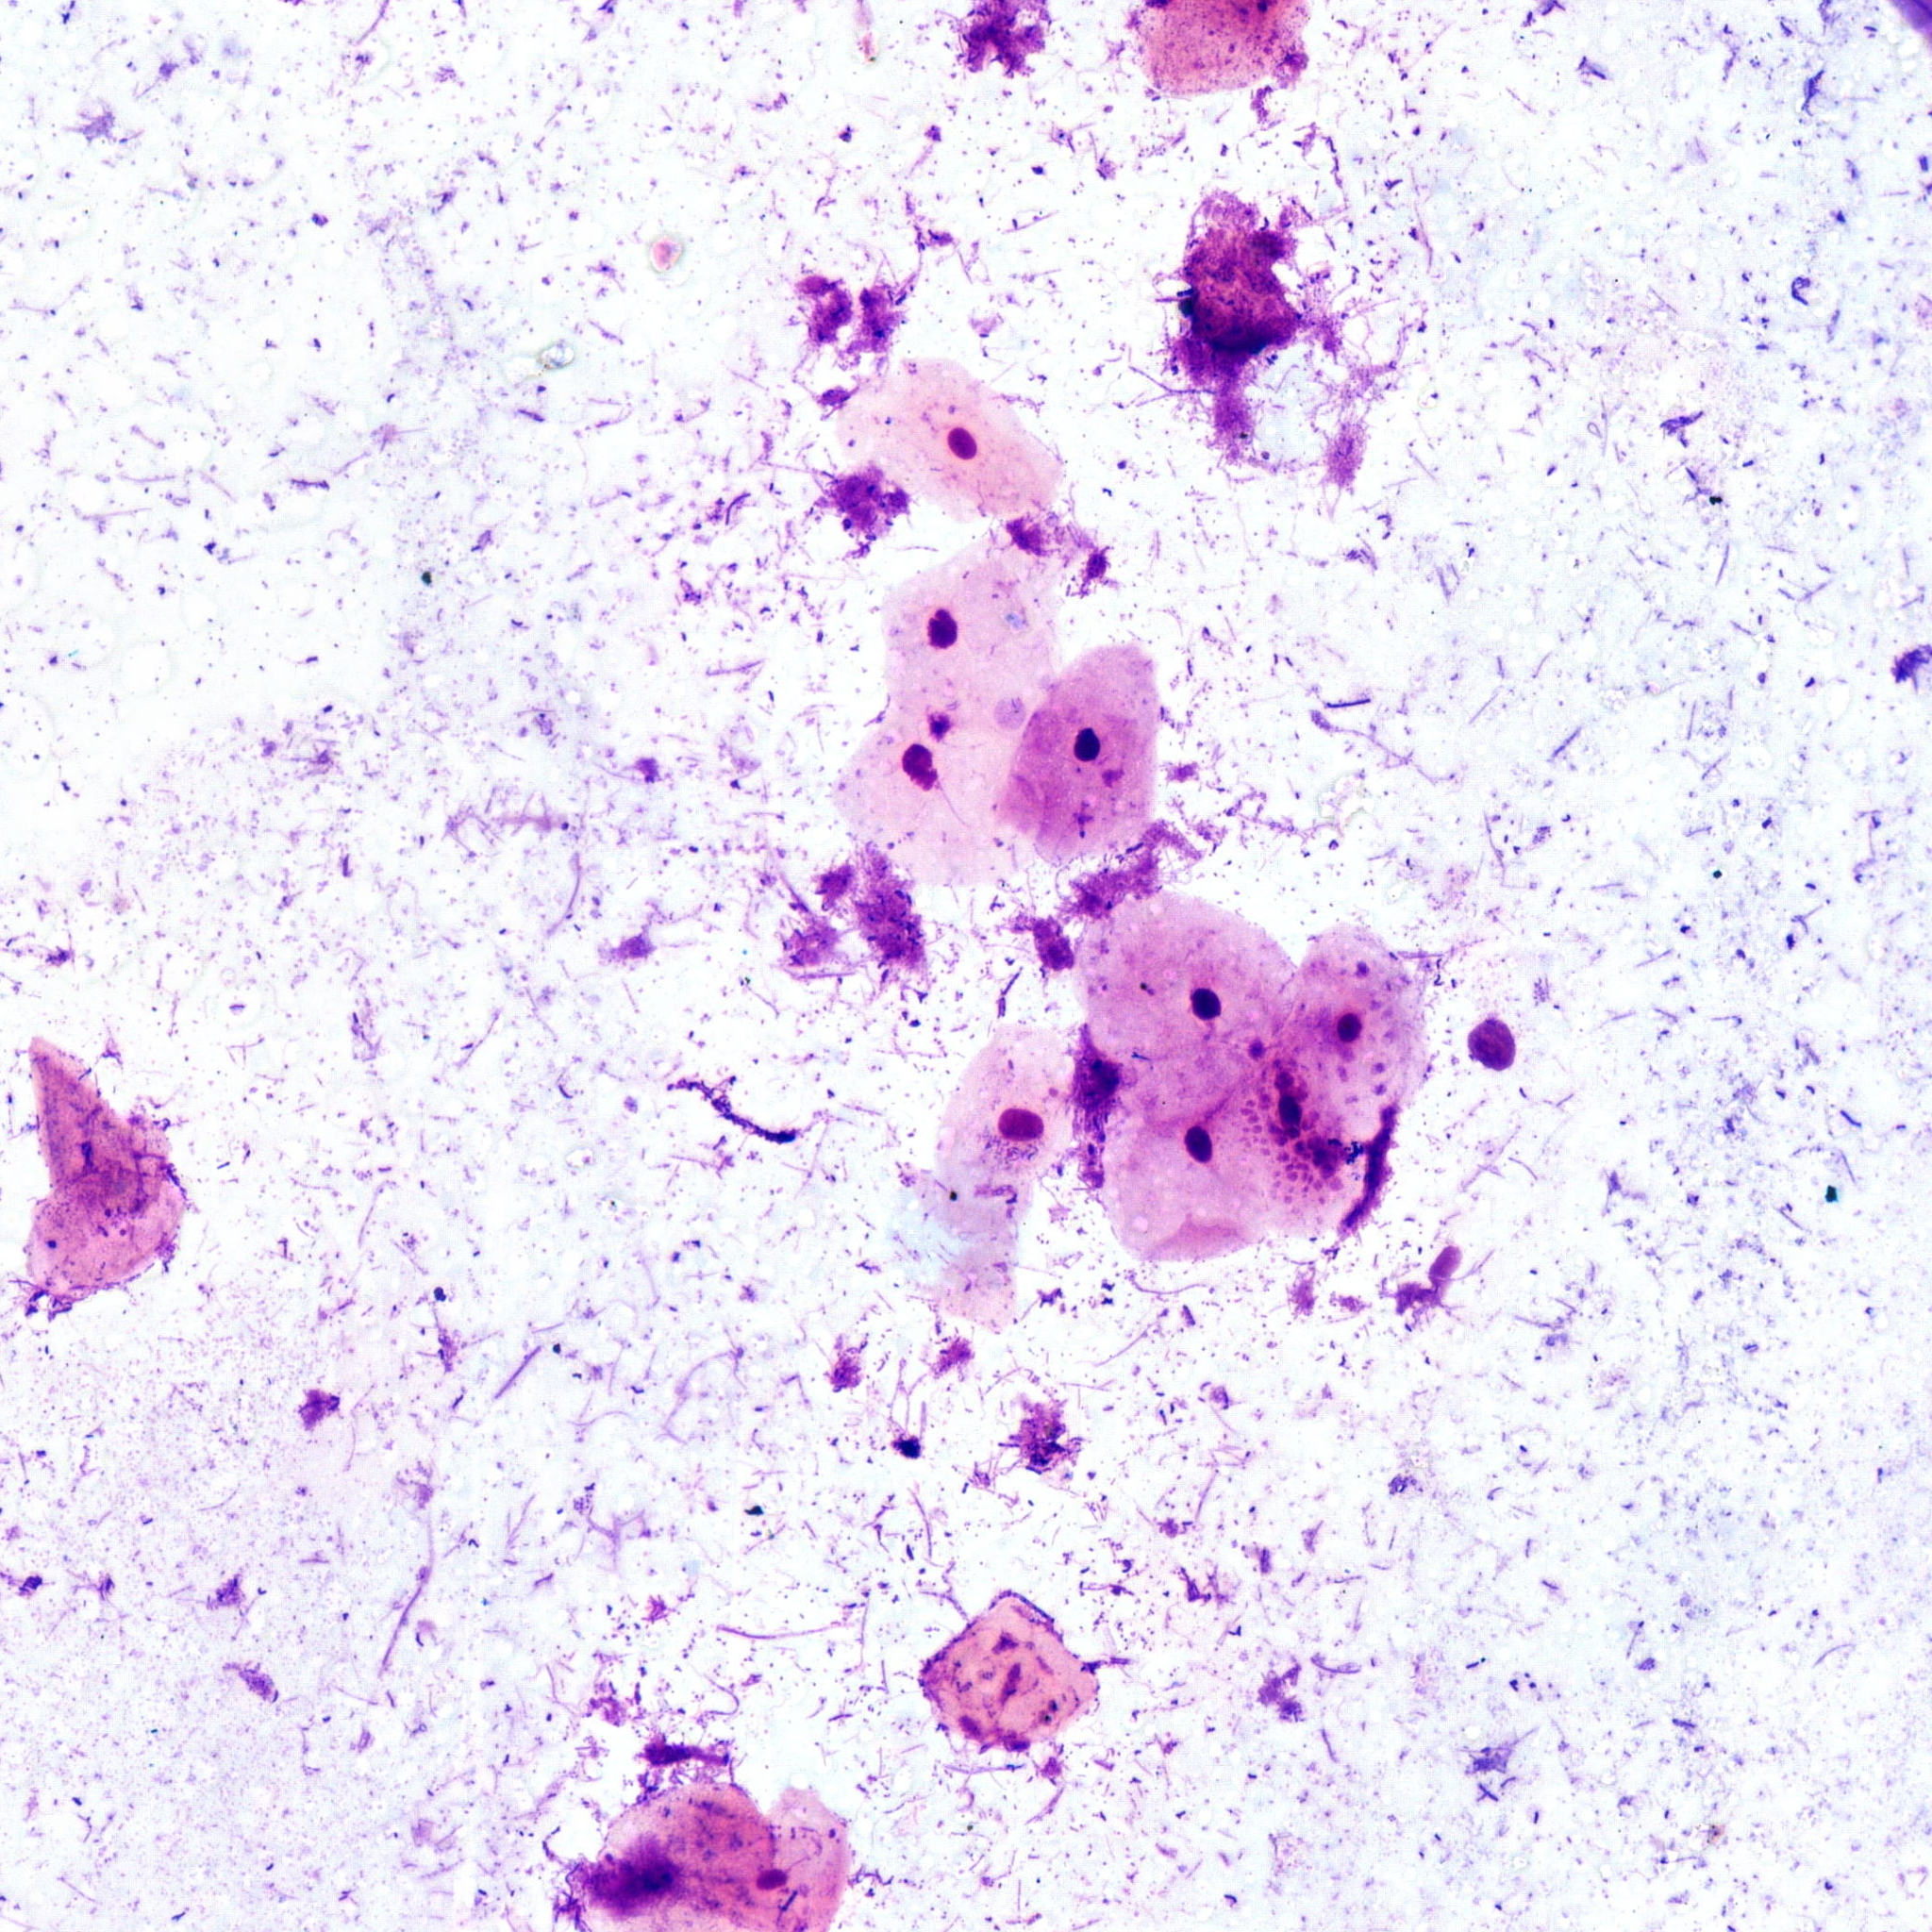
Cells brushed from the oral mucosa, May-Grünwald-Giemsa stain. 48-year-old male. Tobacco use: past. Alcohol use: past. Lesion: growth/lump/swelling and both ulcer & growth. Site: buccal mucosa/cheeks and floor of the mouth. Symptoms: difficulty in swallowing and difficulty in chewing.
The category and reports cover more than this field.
Cytological category of the sample: I of IV, normal or benign squamous epithelial cells, no cytological atypia.
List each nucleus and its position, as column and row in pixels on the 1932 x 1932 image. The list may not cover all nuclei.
Nuclei: column 961, row 443; column 941, row 628; column 1087, row 744; column 920, row 766; column 1205, row 1004; column 1349, row 1027; column 1291, row 1117; column 1020, row 1124; column 1198, row 1143; column 772, row 1878
Original report on the patient: Normal.
Later read of this slide: Normal, poor quality.